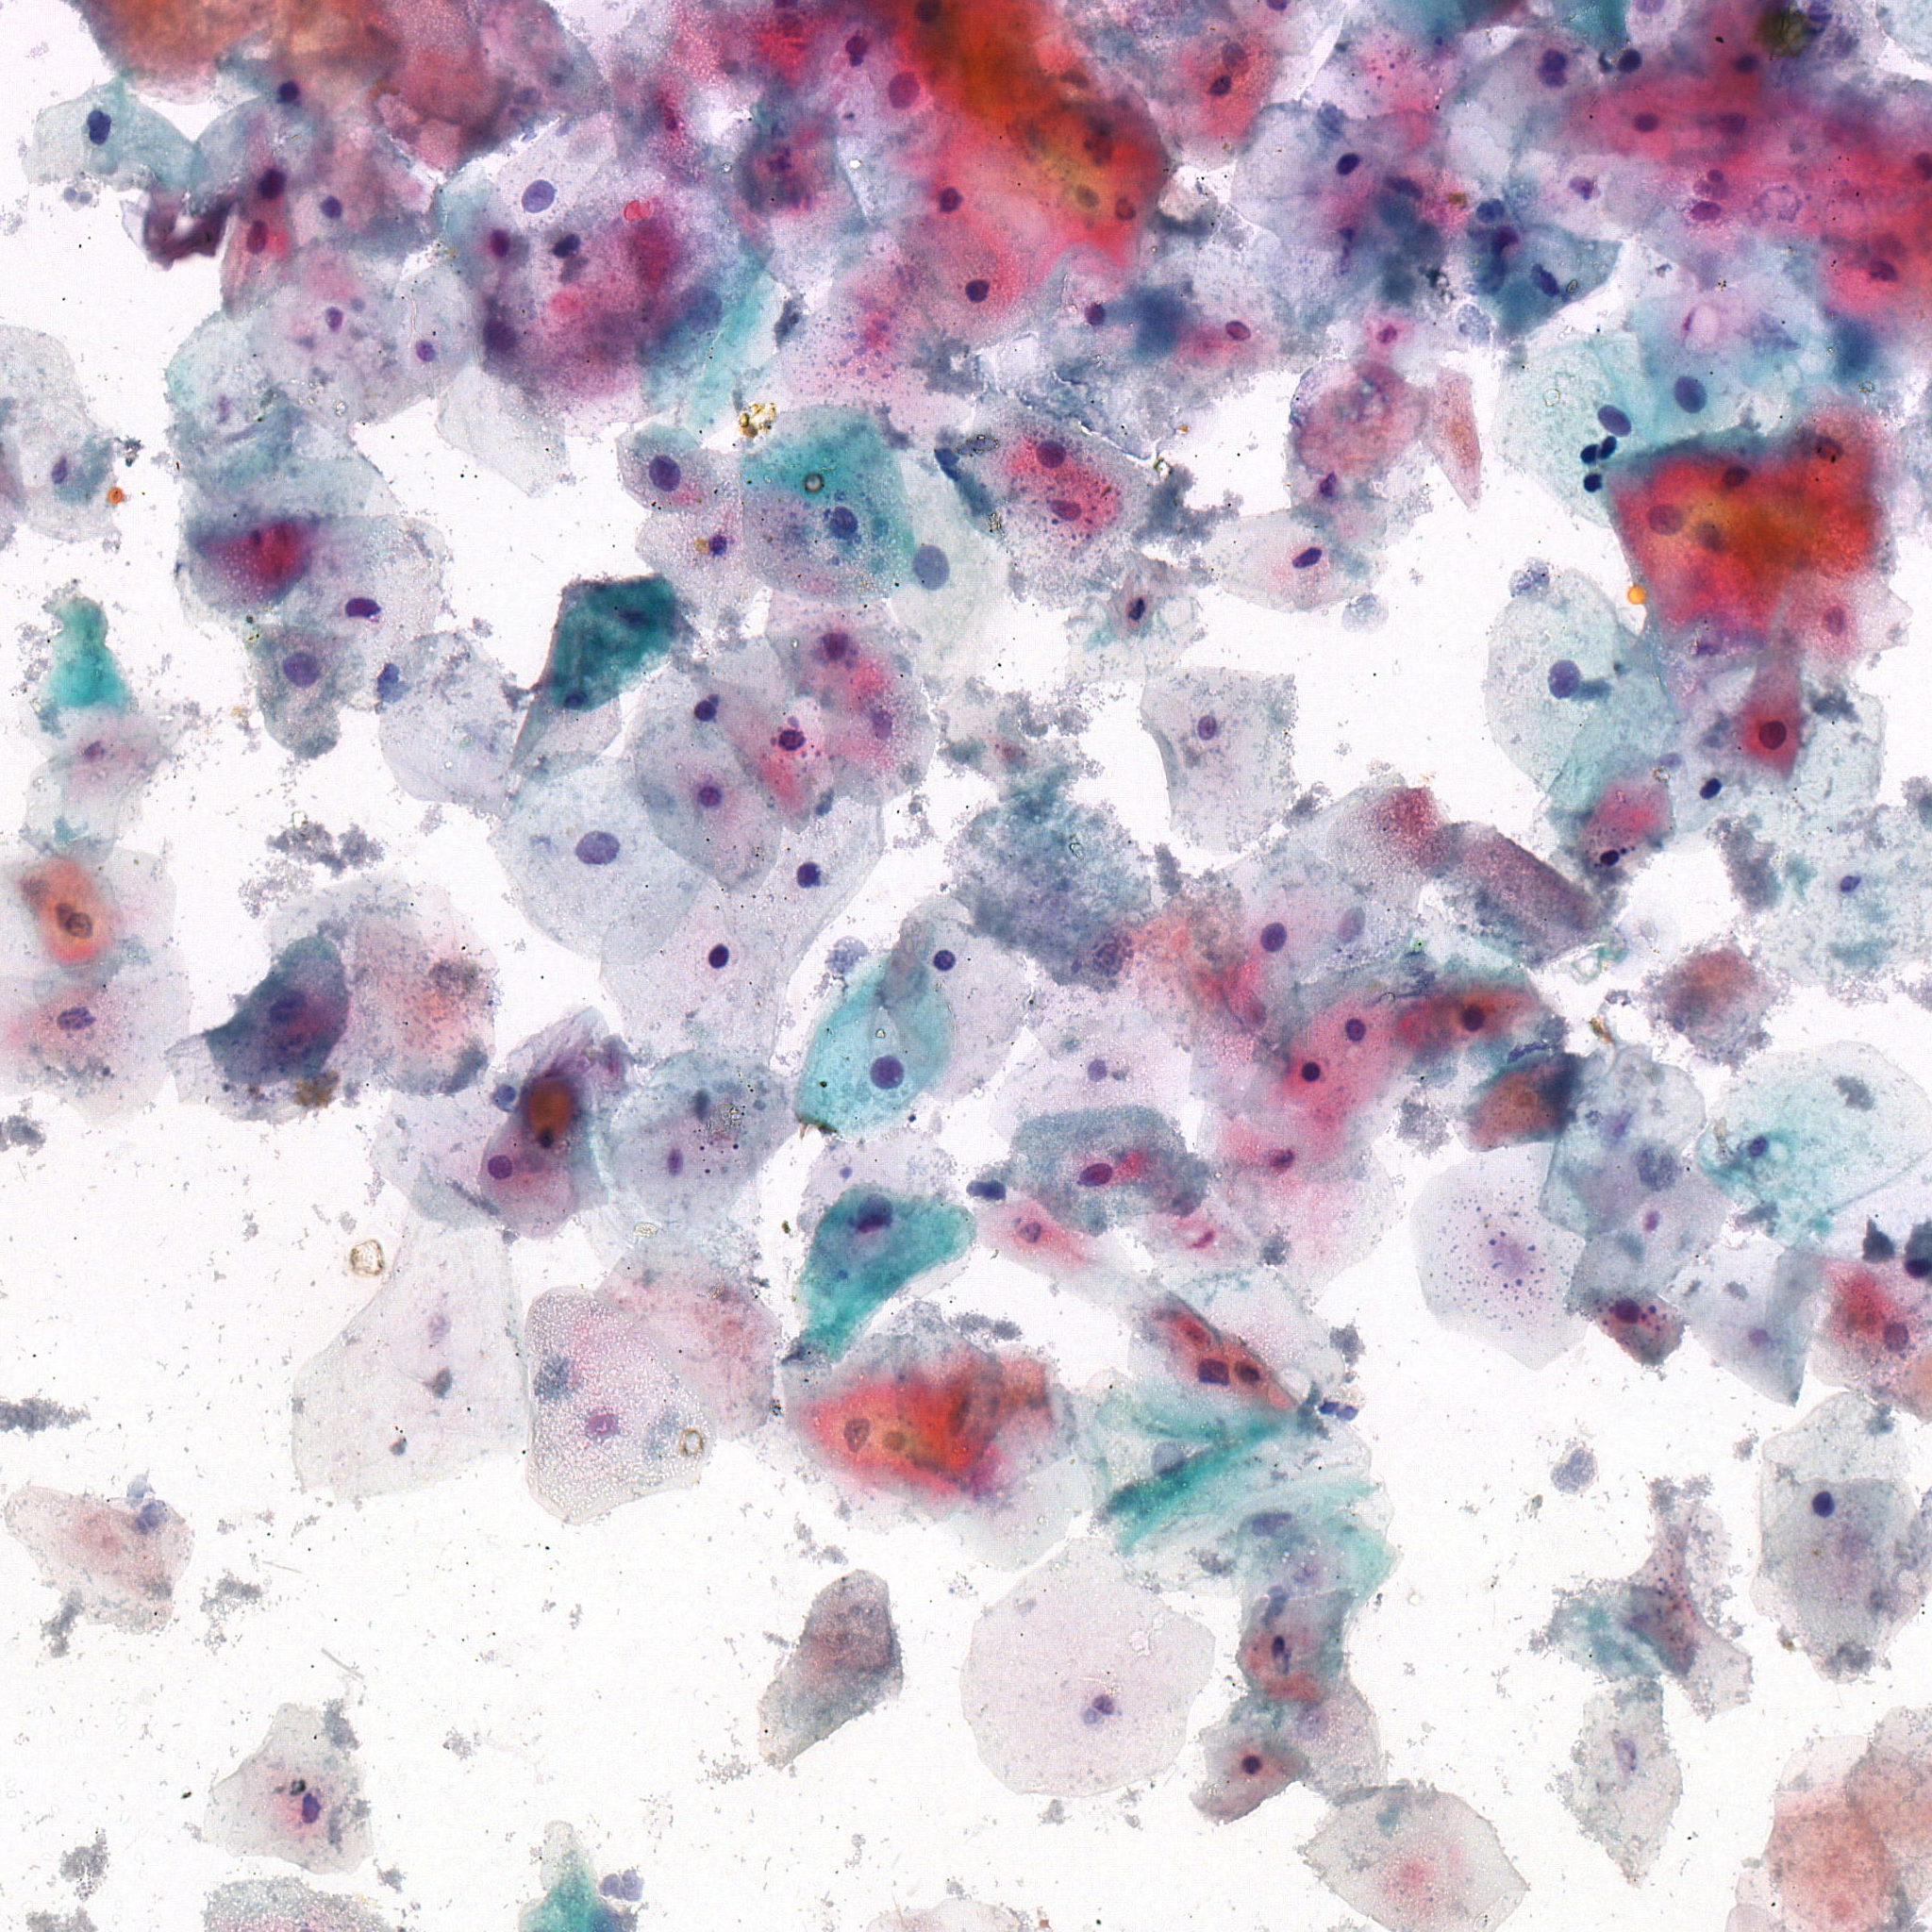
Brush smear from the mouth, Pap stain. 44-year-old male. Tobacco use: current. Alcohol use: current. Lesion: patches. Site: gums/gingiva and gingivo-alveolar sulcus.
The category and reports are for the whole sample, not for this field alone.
Cytological category of the sample: I of IV, benign squamous cells without atypia.
First report, for the patient: Absence of atypical or abnormal cells.
Second report, for this slide: Normal.
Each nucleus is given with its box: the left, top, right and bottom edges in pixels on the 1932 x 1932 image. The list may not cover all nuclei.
Nuclei: left=1265, top=0, right=1289, bottom=9; left=914, top=0, right=943, bottom=25; left=1807, top=0, right=1832, bottom=35; left=844, top=35, right=869, bottom=68; left=1223, top=40, right=1248, bottom=75; left=1618, top=46, right=1644, bottom=73; left=1734, top=54, right=1758, bottom=74; left=1539, top=50, right=1568, bottom=87; left=886, top=72, right=920, bottom=110; left=277, top=79, right=299, bottom=104; left=1633, top=112, right=1660, bottom=134; left=1714, top=113, right=1747, bottom=135; left=84, top=108, right=112, bottom=146; left=1337, top=152, right=1359, bottom=176; left=1911, top=151, right=1932, bottom=181; left=259, top=169, right=287, bottom=201; left=1385, top=177, right=1422, bottom=199; left=1570, top=175, right=1594, bottom=202; left=1074, top=182, right=1100, bottom=209; left=521, top=178, right=557, bottom=214; left=938, top=186, right=962, bottom=214; left=321, top=195, right=342, bottom=220; left=1113, top=197, right=1139, bottom=221; left=1474, top=198, right=1505, bottom=223; left=1690, top=200, right=1721, bottom=221; left=246, top=219, right=267, bottom=256; left=489, top=228, right=510, bottom=258; left=554, top=234, right=580, bottom=259; left=1868, top=258, right=1898, bottom=283; left=1531, top=262, right=1559, bottom=298; left=964, top=279, right=990, bottom=306; left=682, top=288, right=720, bottom=335; left=1083, top=302, right=1107, bottom=326; left=323, top=307, right=343, bottom=332; left=1224, top=320, right=1251, bottom=341; left=1376, top=325, right=1396, bottom=343; left=482, top=318, right=515, bottom=354; left=412, top=339, right=438, bottom=363; left=1674, top=376, right=1707, bottom=413; left=1597, top=405, right=1631, bottom=437; left=1036, top=441, right=1065, bottom=468; left=932, top=447, right=961, bottom=481; left=50, top=457, right=70, bottom=486; left=650, top=456, right=682, bottom=492; left=1724, top=465, right=1750, bottom=488; left=1319, top=471, right=1337, bottom=499; left=1049, top=499, right=1082, bottom=523; left=1647, top=503, right=1682, bottom=536; left=828, top=505, right=859, bottom=542; left=1694, top=519, right=1730, bottom=554; left=708, top=534, right=728, bottom=557; left=1291, top=545, right=1323, bottom=569; left=913, top=545, right=949, bottom=591; left=345, top=596, right=380, bottom=618; left=1126, top=597, right=1147, bottom=623; left=620, top=607, right=646, bottom=627; left=1821, top=605, right=1845, bottom=637; left=820, top=631, right=850, bottom=660; left=281, top=651, right=324, bottom=688; left=1546, top=658, right=1581, bottom=699; left=375, top=663, right=412, bottom=707; left=564, top=690, right=585, bottom=708; left=695, top=693, right=720, bottom=721; left=869, top=708, right=891, bottom=740; left=1197, top=714, right=1215, bottom=741; left=1759, top=719, right=1787, bottom=753; left=777, top=729, right=807, bottom=752; left=1699, top=777, right=1723, bottom=800; left=697, top=785, right=721, bottom=808; left=576, top=830, right=621, bottom=866; left=1599, top=849, right=1619, bottom=867; left=796, top=860, right=821, bottom=889; left=1840, top=874, right=1862, bottom=893; left=1339, top=908, right=1362, bottom=941; left=67, top=915, right=91, bottom=939; left=1262, top=923, right=1288, bottom=954; left=708, top=943, right=730, bottom=969; left=934, top=949, right=958, bottom=973; left=271, top=990, right=306, bottom=1023; left=1462, top=1004, right=1486, bottom=1032; left=57, top=1007, right=95, bottom=1030; left=1343, top=1019, right=1368, bottom=1041; left=1088, top=1059, right=1106, bottom=1082; left=1299, top=1060, right=1322, bottom=1083; left=870, top=1056, right=906, bottom=1092; left=491, top=1084, right=517, bottom=1112; left=536, top=1125, right=555, bottom=1150; left=1747, top=1135, right=1768, bottom=1156; left=1270, top=1146, right=1297, bottom=1176; left=667, top=1147, right=683, bottom=1176; left=1639, top=1142, right=1677, bottom=1190; left=487, top=1154, right=515, bottom=1180; left=1079, top=1163, right=1112, bottom=1187; left=852, top=1194, right=893, bottom=1233; left=1905, top=1257, right=1931, bottom=1279; left=1607, top=1298, right=1641, bottom=1326; left=1884, top=1322, right=1909, bottom=1355; left=1197, top=1358, right=1231, bottom=1388; left=585, top=1412, right=619, bottom=1443; left=845, top=1417, right=870, bottom=1452; left=1811, top=1491, right=1834, bottom=1519; left=1271, top=1635, right=1285, bottom=1658; left=1092, top=1693, right=1114, bottom=1718; left=1241, top=1754, right=1261, bottom=1776; left=302, top=1792, right=320, bottom=1823